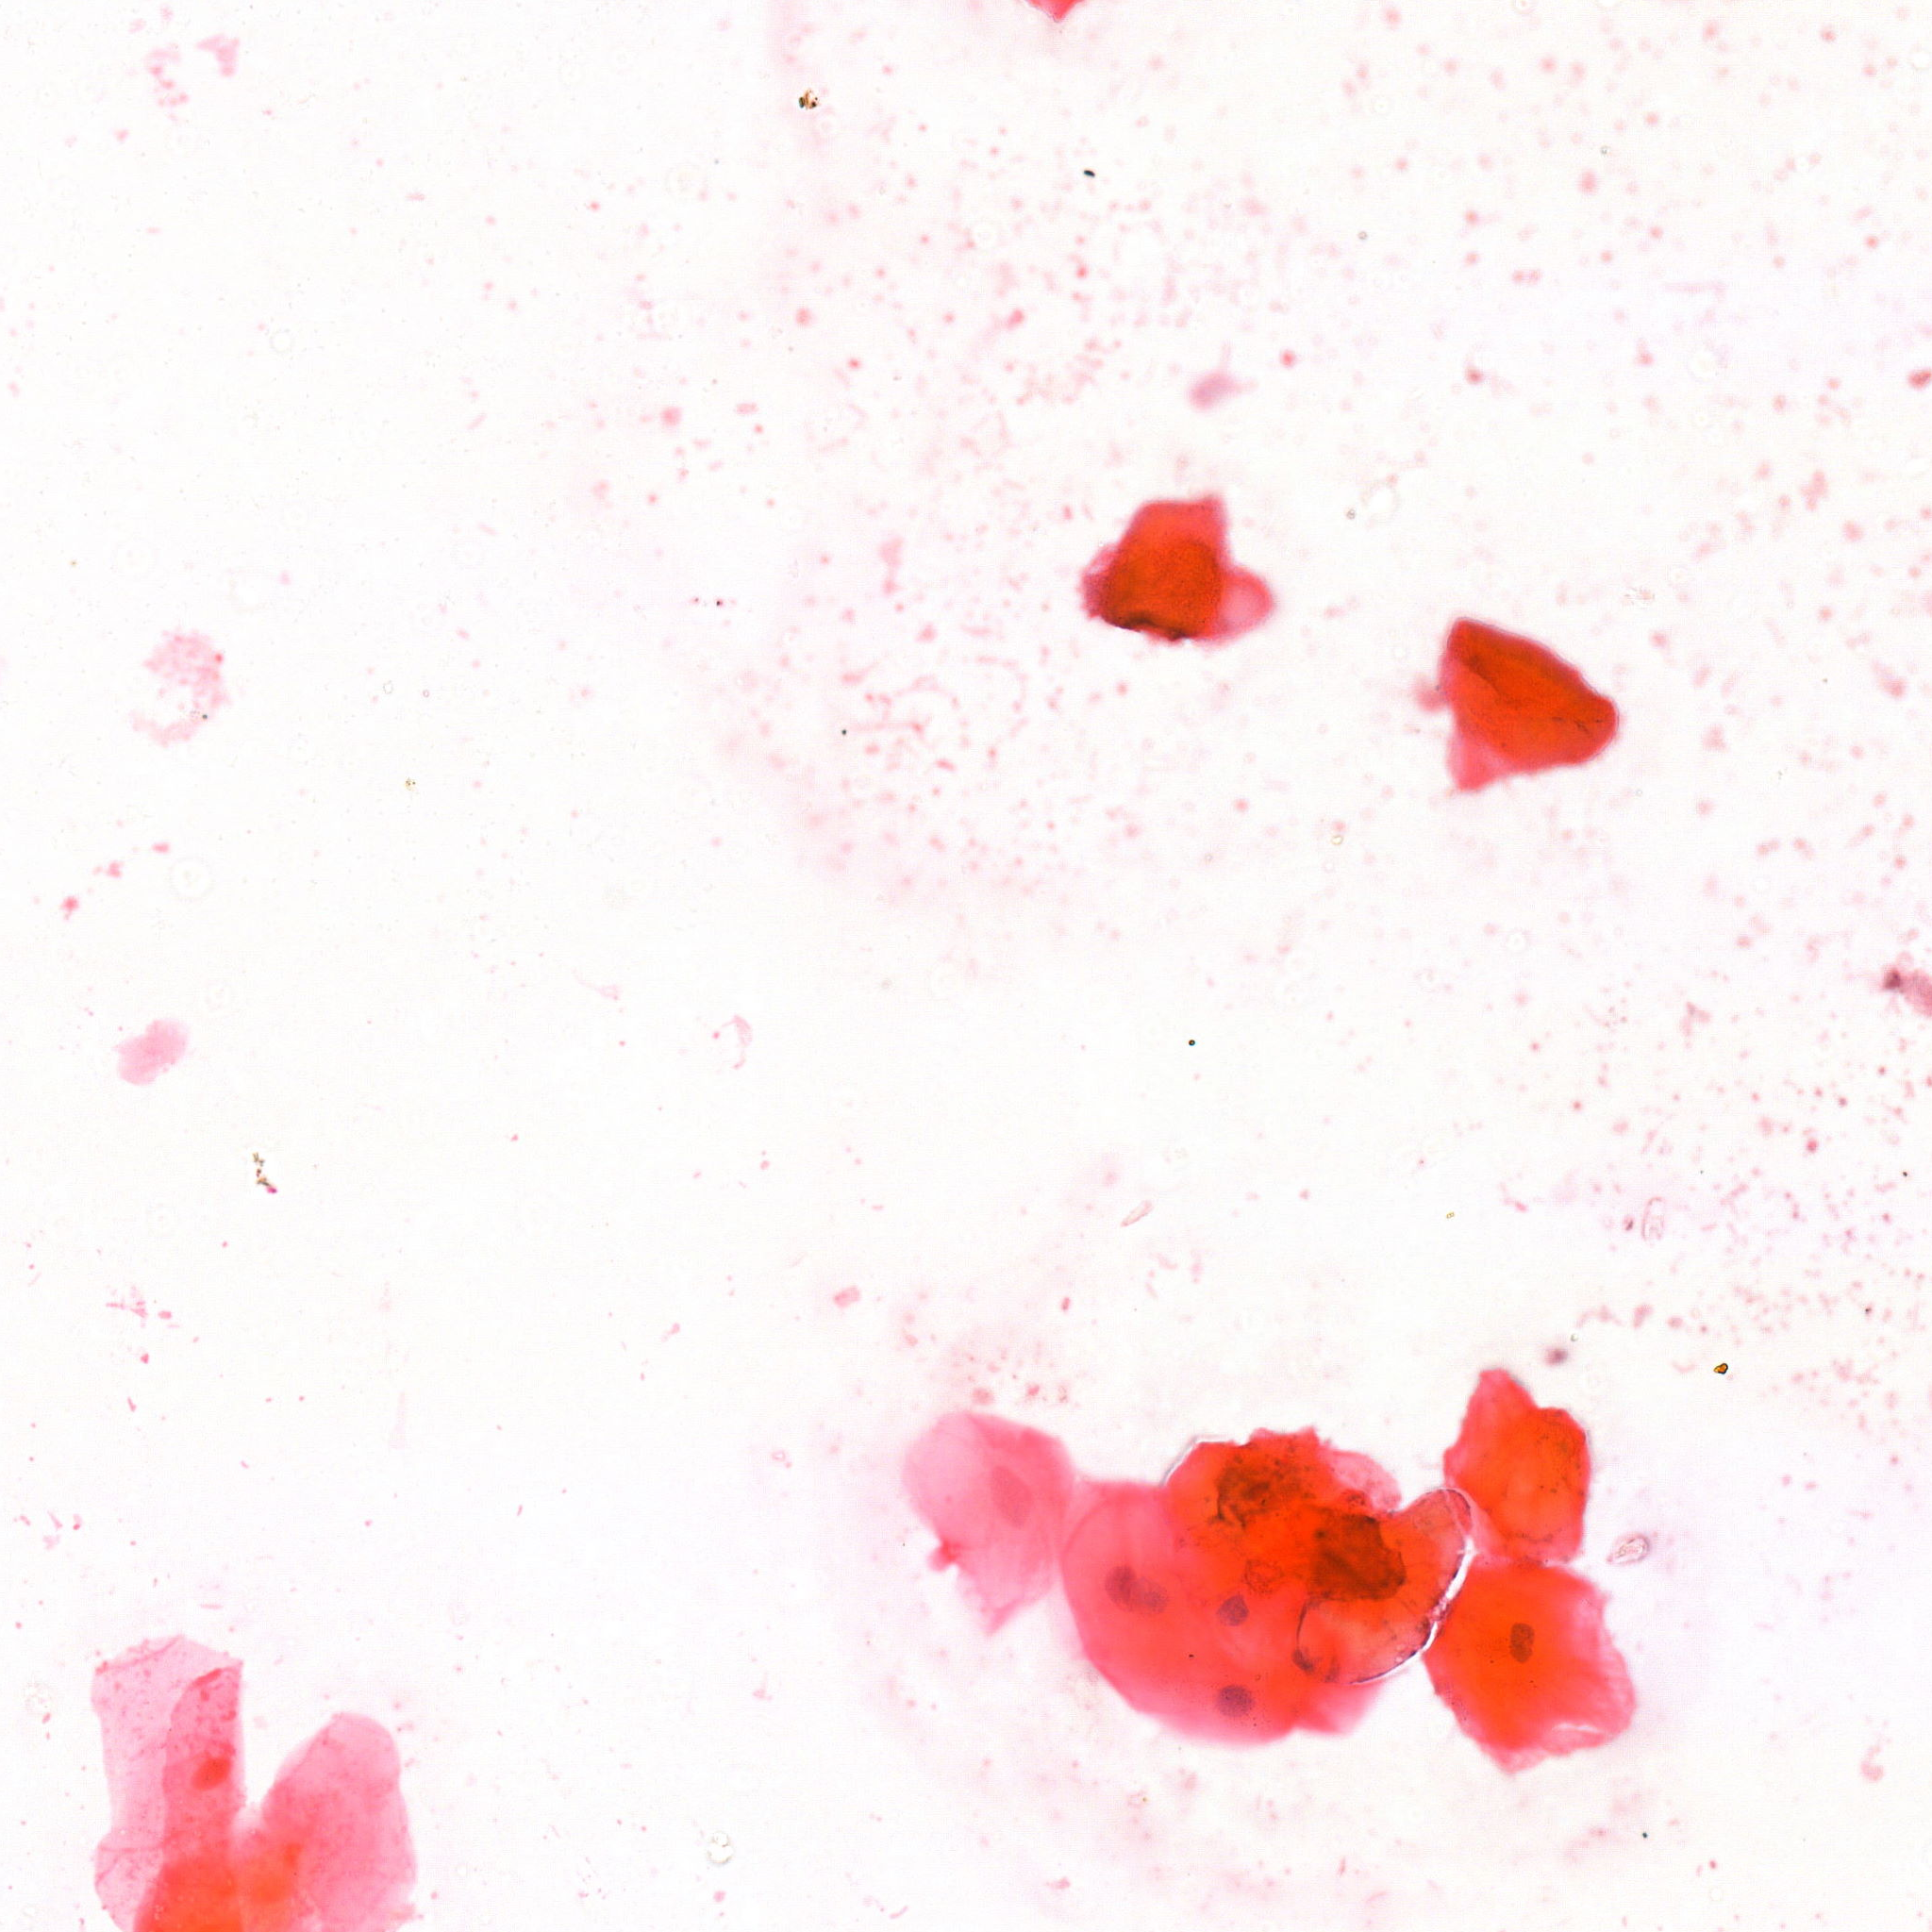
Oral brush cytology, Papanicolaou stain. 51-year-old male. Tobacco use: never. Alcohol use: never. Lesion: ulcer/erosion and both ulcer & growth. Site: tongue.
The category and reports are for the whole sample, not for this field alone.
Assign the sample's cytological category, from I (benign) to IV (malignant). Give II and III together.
Category IV: malignant cells.
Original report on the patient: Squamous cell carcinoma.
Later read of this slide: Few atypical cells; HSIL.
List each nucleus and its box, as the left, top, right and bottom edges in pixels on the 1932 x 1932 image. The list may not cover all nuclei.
Nuclei: left=988, top=1466, right=1031, bottom=1528; left=1104, top=1564, right=1166, bottom=1615; left=1219, top=1597, right=1247, bottom=1626; left=1510, top=1623, right=1534, bottom=1664; left=1214, top=1684, right=1254, bottom=1720; left=190, top=1756, right=234, bottom=1792